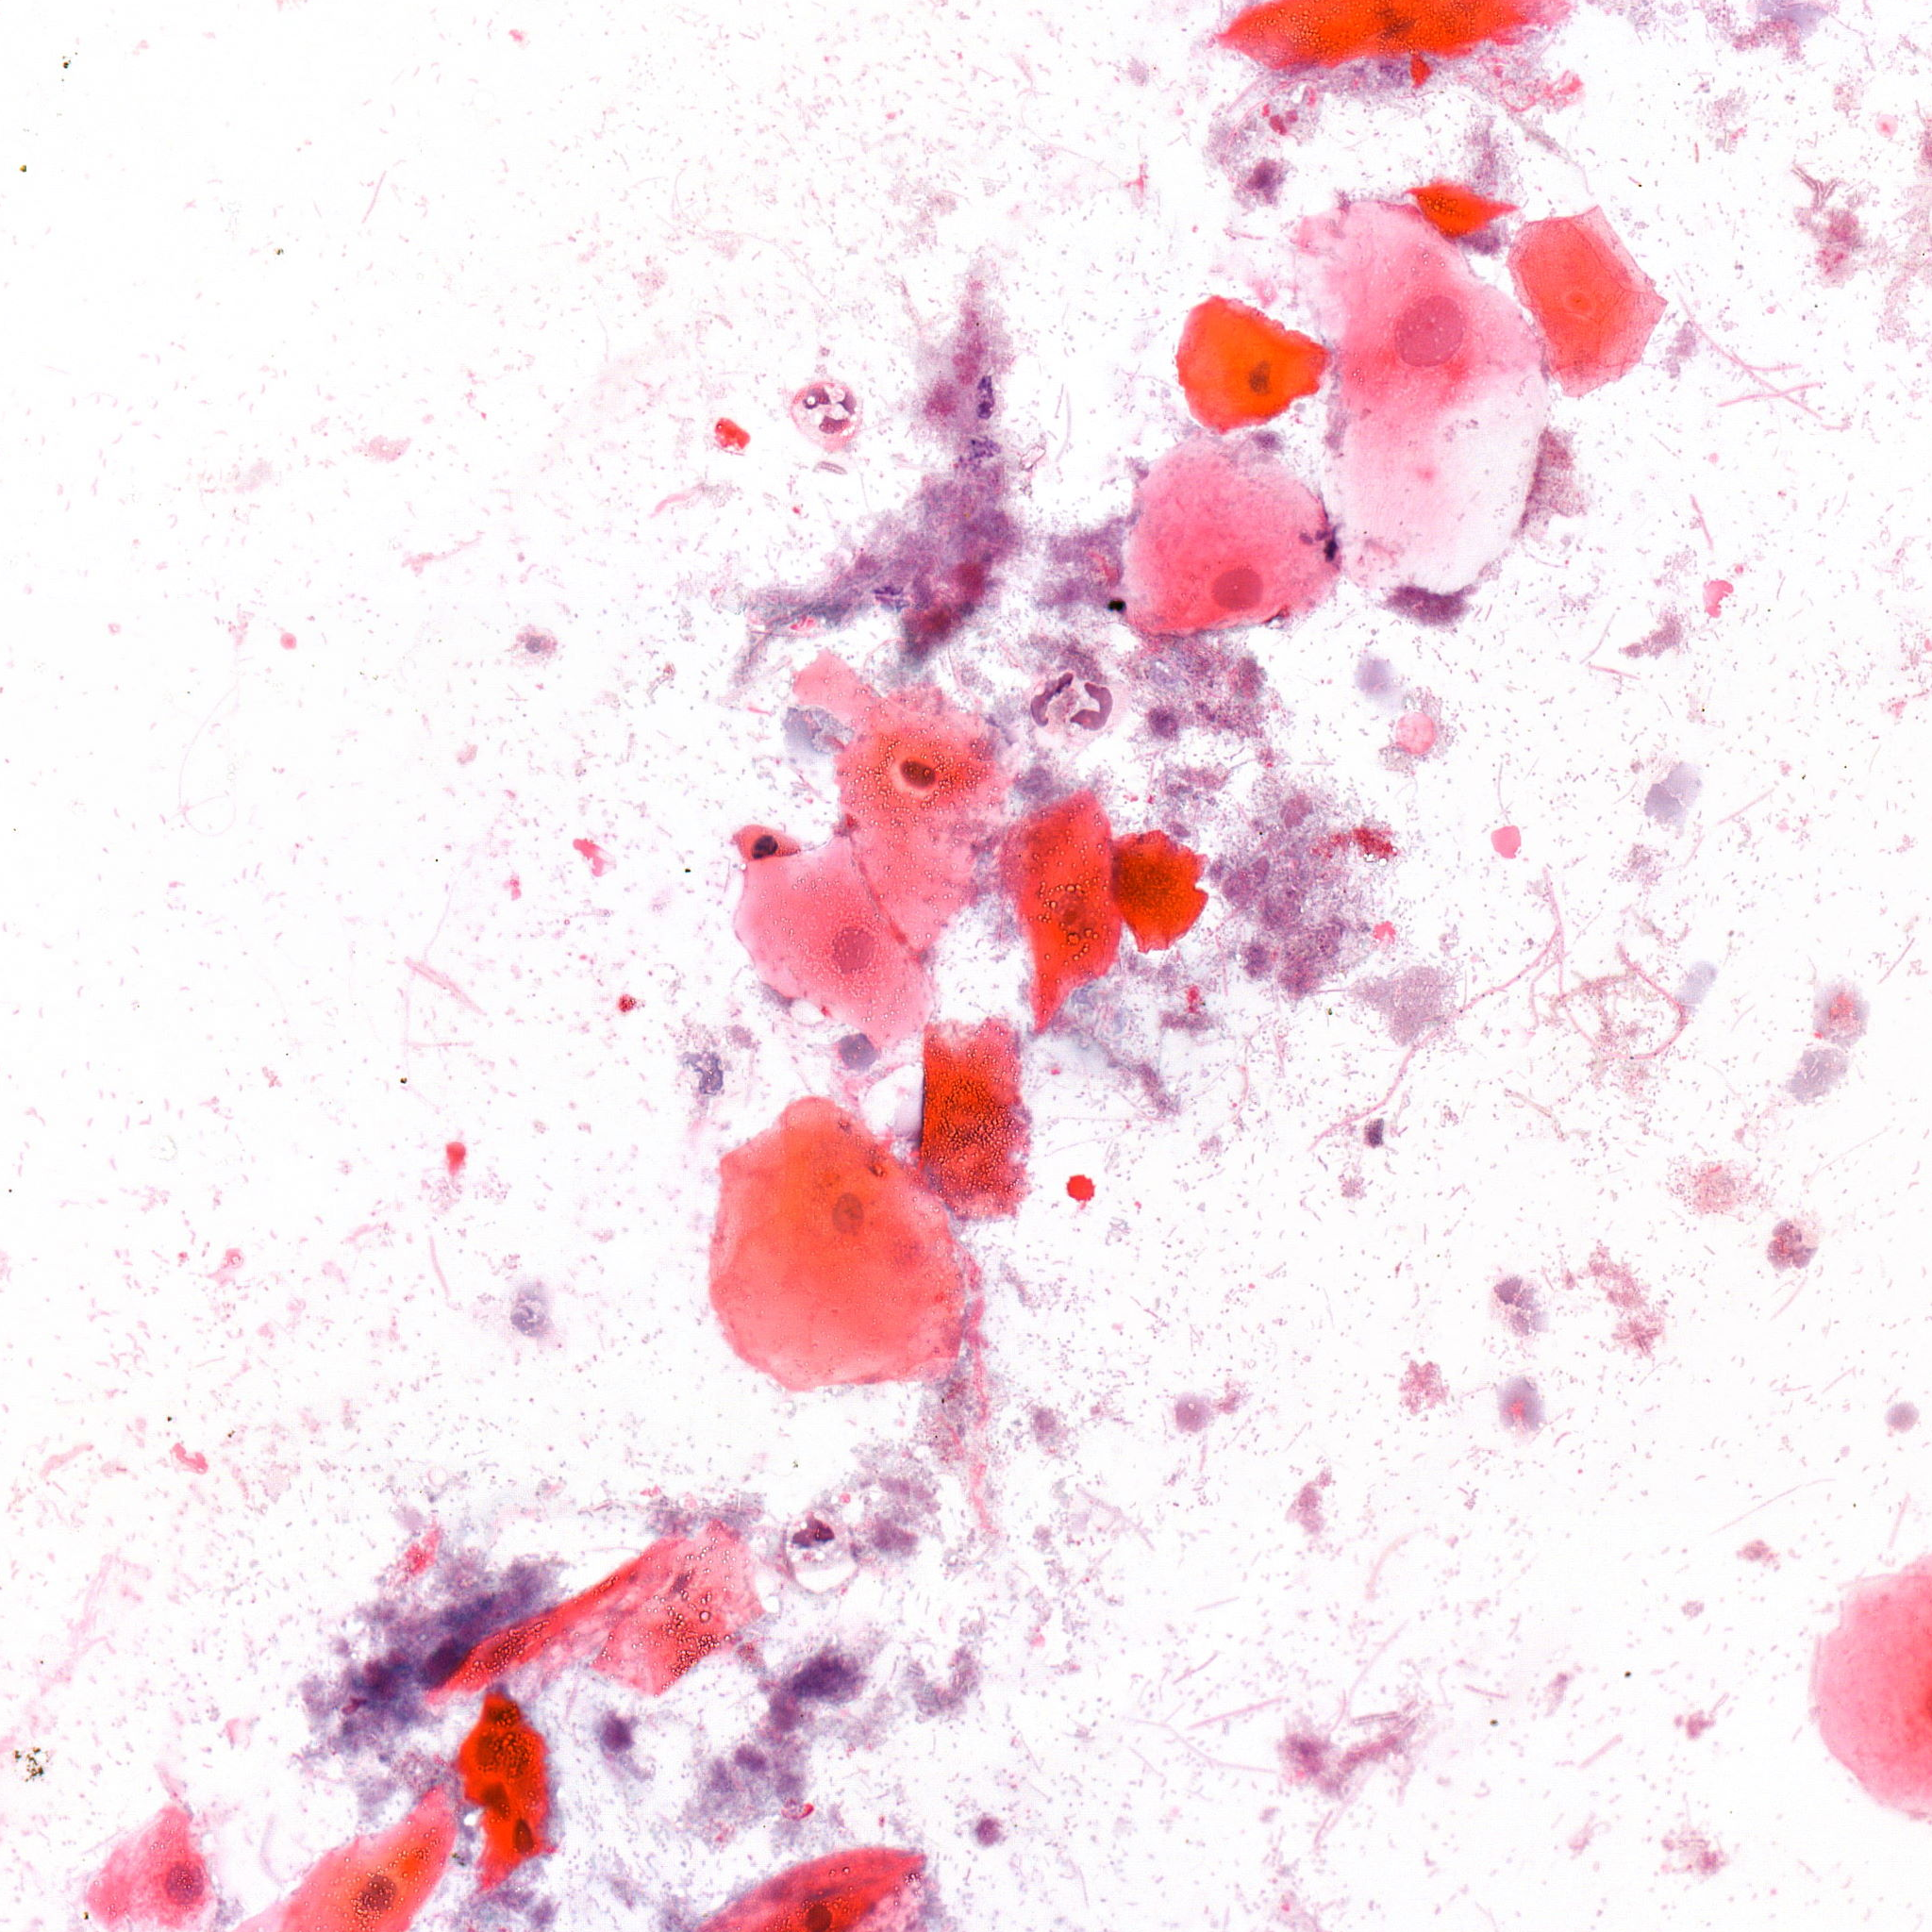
Brush smear from the mouth, Pap stain.
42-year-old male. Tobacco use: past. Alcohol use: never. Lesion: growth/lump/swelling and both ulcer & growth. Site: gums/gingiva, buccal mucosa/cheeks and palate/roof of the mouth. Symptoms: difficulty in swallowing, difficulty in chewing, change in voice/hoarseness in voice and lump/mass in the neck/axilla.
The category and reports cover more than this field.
Cytological category of the sample: II or III of IV, mild changes up to atypical or suspicious cells, not definitely malignant.
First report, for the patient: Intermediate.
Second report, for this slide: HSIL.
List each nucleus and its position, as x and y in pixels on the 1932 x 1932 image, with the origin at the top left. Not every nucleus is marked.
Nuclei: x=1427, y=332; x=1260, y=379; x=1238, y=590; x=918, y=775; x=854, y=952; x=849, y=1213; x=497, y=1800; x=525, y=1836; x=184, y=1885; x=377, y=1893; x=818, y=1919